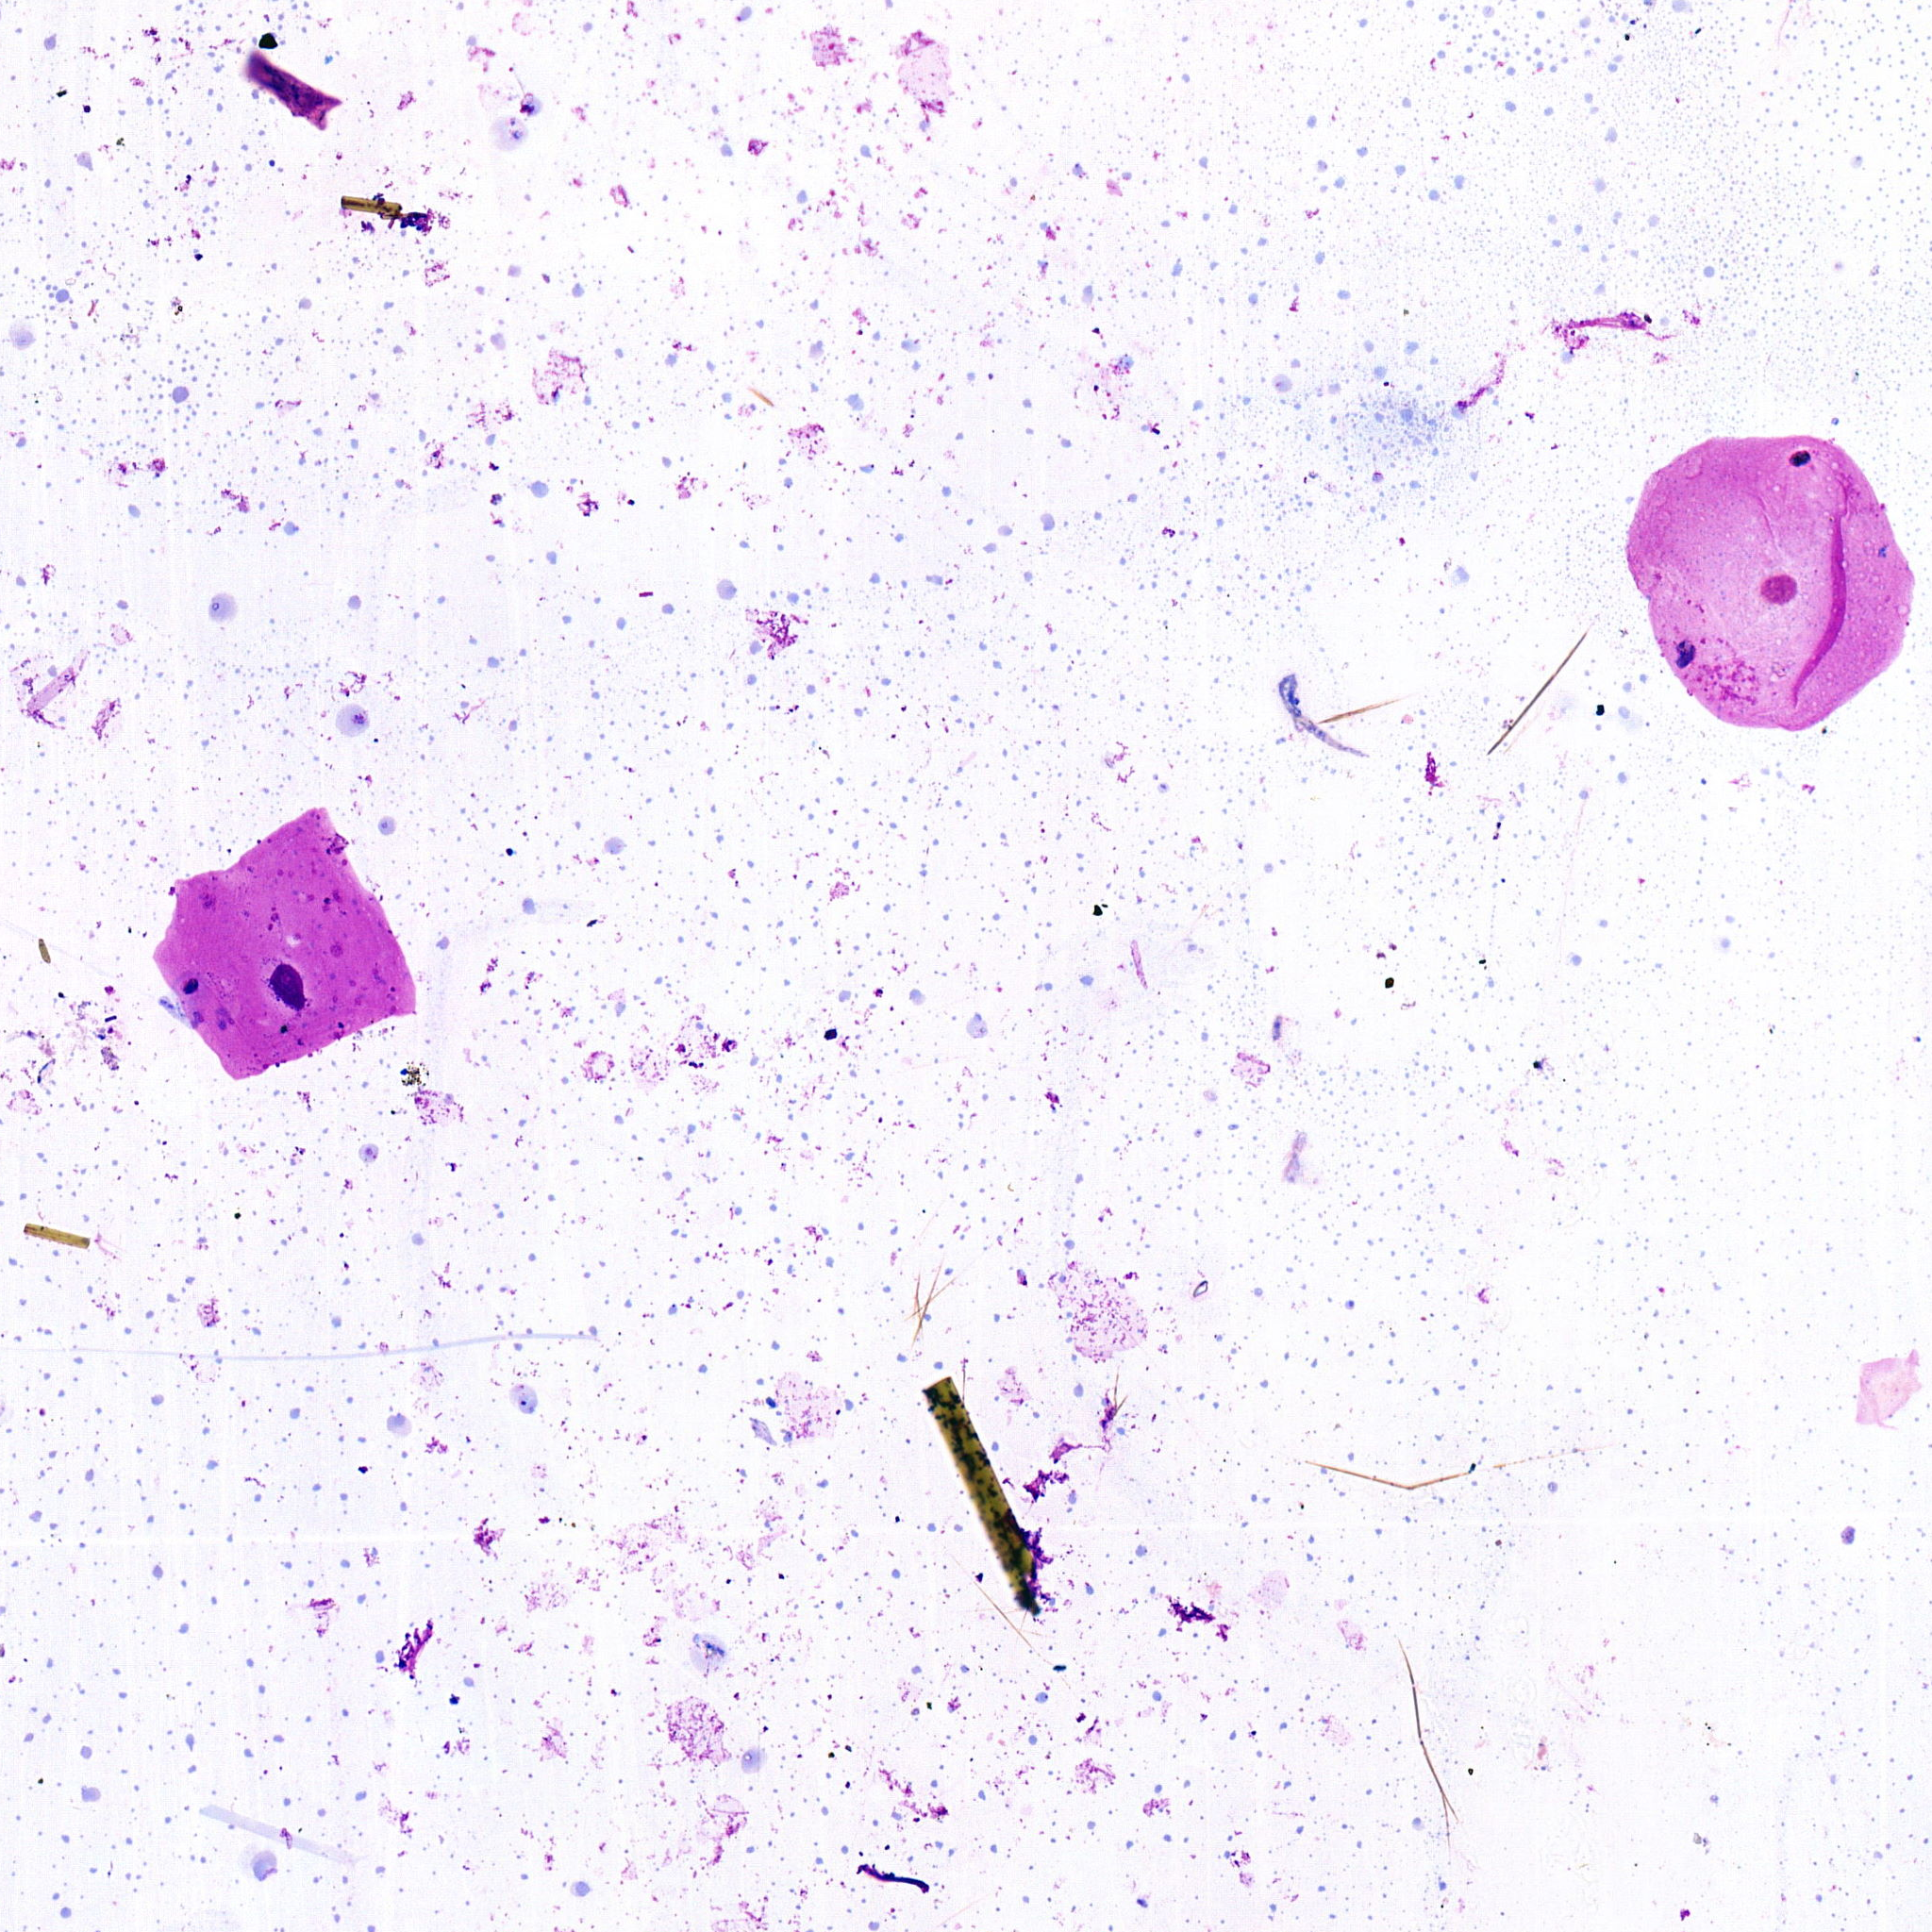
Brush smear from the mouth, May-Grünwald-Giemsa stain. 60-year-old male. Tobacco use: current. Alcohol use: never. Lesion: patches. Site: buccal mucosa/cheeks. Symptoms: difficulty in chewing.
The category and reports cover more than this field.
The sample was graded category I on a scale from I to IV: normal or benign squamous epithelial cells, no cytological atypia.
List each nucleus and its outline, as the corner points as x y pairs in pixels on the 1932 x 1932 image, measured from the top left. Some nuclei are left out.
Nucleus at [1759 592 1761 599 1765 602 1786 605 1795 595 1796 580 1788 574 1772 574 1760 584]
Nucleus at [269 974 269 986 274 993 283 999 290 1008 300 1009 304 1003 303 983 295 969 291 965 279 965 275 967]
First report, for the patient: Normal.
Second report, for this slide: NILM.